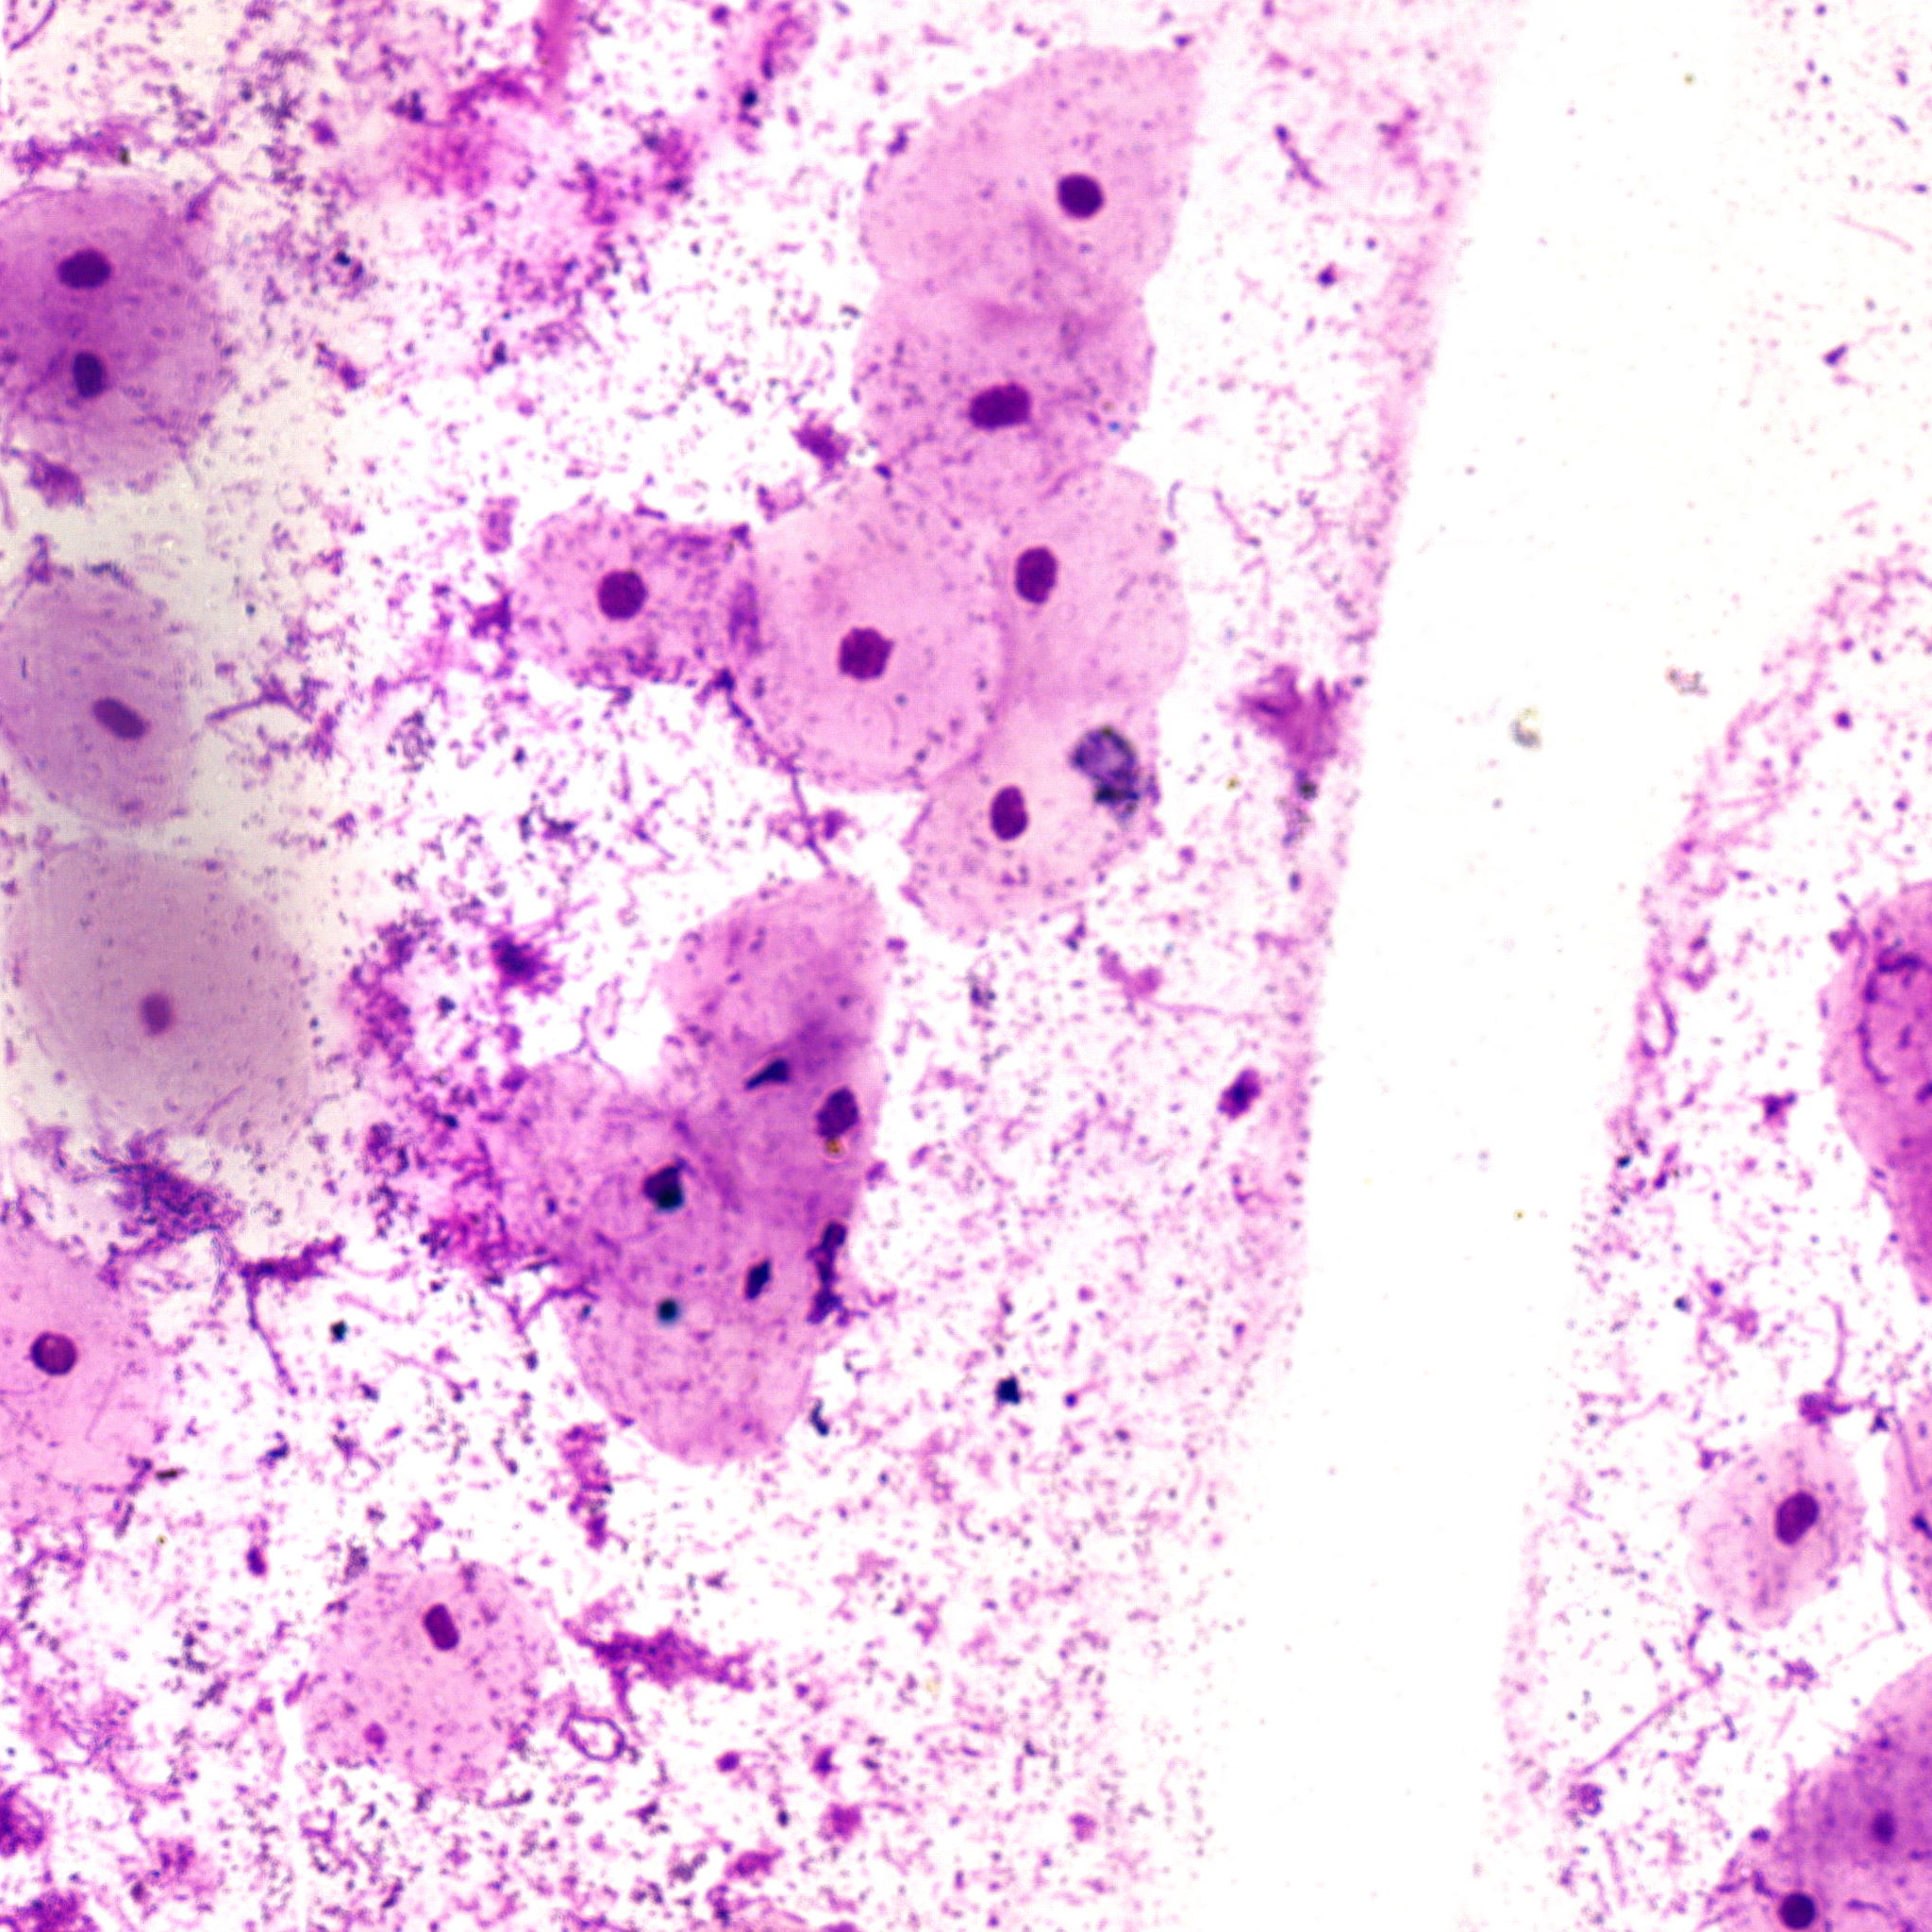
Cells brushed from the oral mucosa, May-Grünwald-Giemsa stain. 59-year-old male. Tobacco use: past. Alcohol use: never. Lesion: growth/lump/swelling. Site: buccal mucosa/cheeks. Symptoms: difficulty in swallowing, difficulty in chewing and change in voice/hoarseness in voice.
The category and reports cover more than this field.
Sample category II or III (scale I to IV): changes from mild to suspicious, short of a definite malignant diagnosis.
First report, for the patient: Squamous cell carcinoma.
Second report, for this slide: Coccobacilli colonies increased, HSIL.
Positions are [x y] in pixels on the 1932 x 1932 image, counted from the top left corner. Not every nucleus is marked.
Nuclei: [1079 195]; [84 268]; [90 374]; [999 406]; [1035 575]; [622 594]; [864 653]; [120 718]; [1008 813]; [157 1013]; [836 1113]; [664 1189]; [54 1353]; [1797 1517]; [441 1627]; [1798 1909]